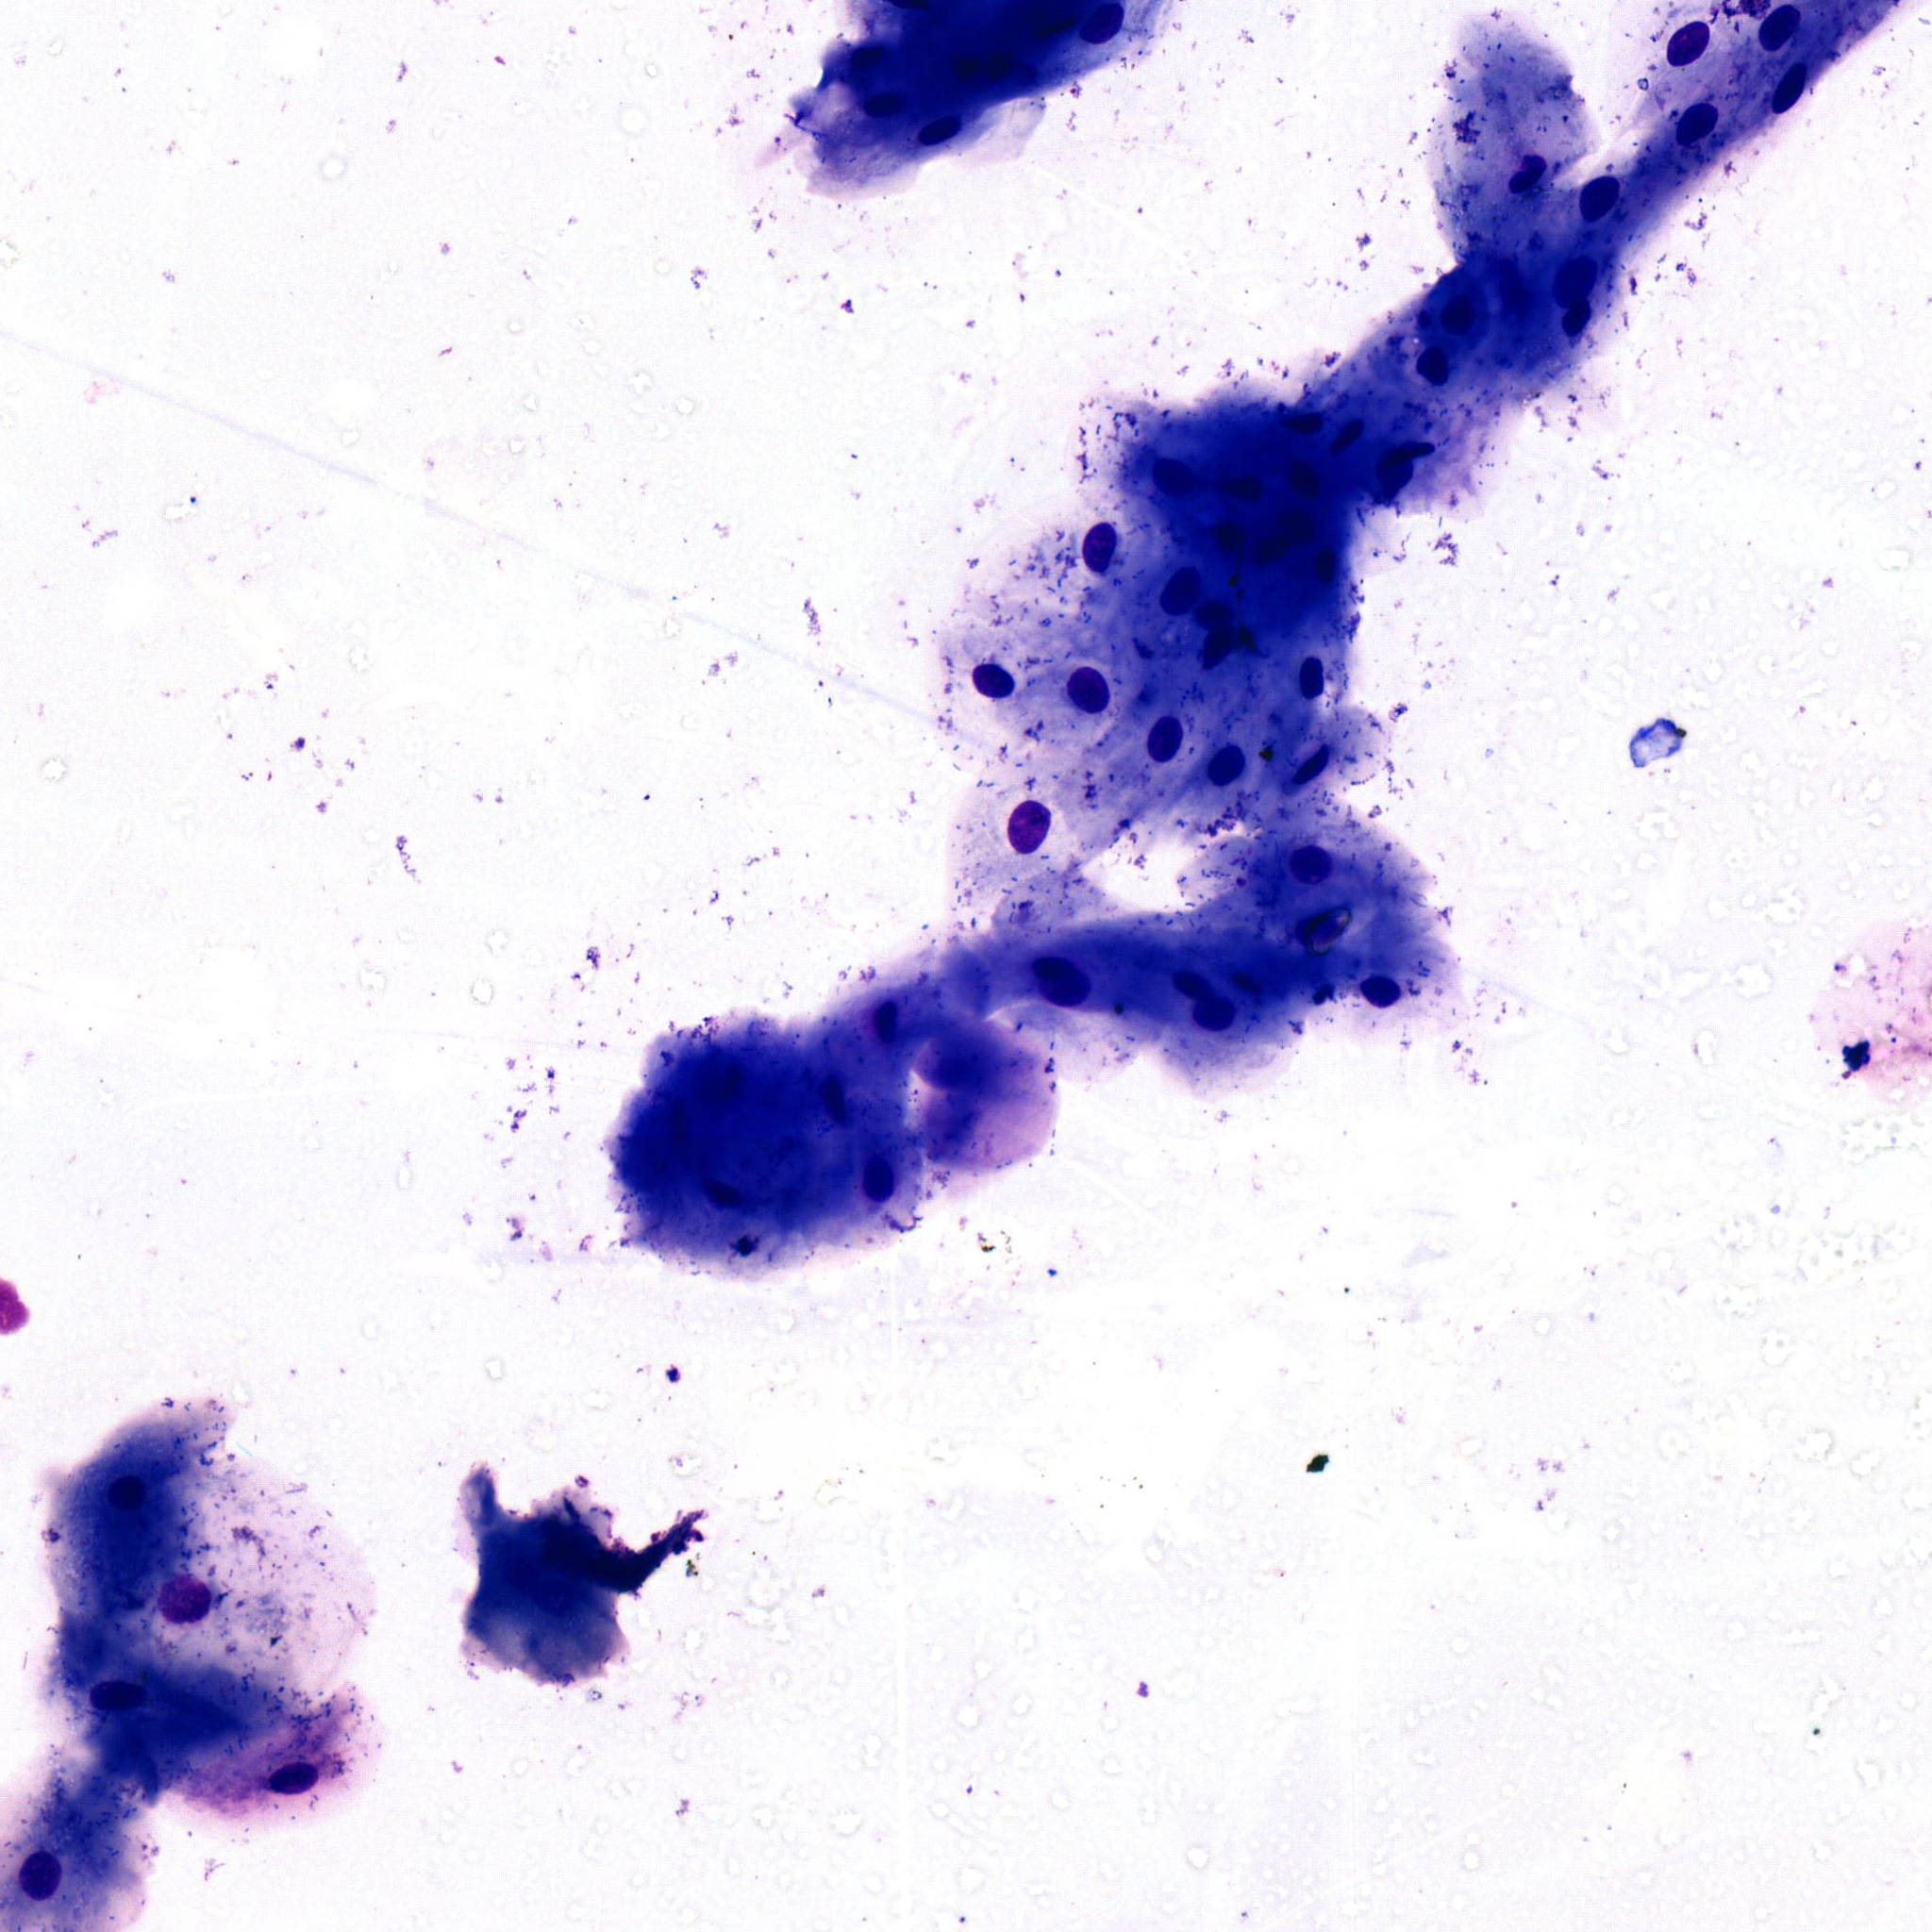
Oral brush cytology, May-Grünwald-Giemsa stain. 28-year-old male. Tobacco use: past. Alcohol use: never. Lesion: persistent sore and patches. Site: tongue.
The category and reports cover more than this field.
The sample was graded category I on a scale from I to IV: normal or benign squamous epithelial cells, no cytological atypia.
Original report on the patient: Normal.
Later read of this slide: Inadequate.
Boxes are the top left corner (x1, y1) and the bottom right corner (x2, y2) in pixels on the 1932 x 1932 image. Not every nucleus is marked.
Nuclei: x1=1081, y1=0, x2=1123, y2=42; x1=1758, y1=5, x2=1801, y2=51; x1=1666, y1=21, x2=1709, y2=67; x1=1771, y1=62, x2=1808, y2=113; x1=1674, y1=102, x2=1718, y2=147; x1=1579, y1=175, x2=1619, y2=224; x1=1555, y1=258, x2=1596, y2=308; x1=1442, y1=297, x2=1475, y2=334; x1=1417, y1=346, x2=1447, y2=386; x1=1154, y1=459, x2=1194, y2=495; x1=1081, y1=522, x2=1118, y2=574; x1=1159, y1=569, x2=1198, y2=614; x1=1297, y1=656, x2=1325, y2=699; x1=972, y1=661, x2=1015, y2=700; x1=1066, y1=666, x2=1110, y2=713; x1=1146, y1=715, x2=1183, y2=762; x1=1206, y1=744, x2=1245, y2=786; x1=1006, y1=799, x2=1051, y2=855; x1=1289, y1=846, x2=1331, y2=883; x1=1039, y1=970, x2=1088, y2=1004; x1=1361, y1=977, x2=1400, y2=1008; x1=1192, y1=999, x2=1233, y2=1028; x1=862, y1=1157, x2=894, y2=1200; x1=158, y1=1573, x2=214, y2=1624; x1=17, y1=1849, x2=61, y2=1900